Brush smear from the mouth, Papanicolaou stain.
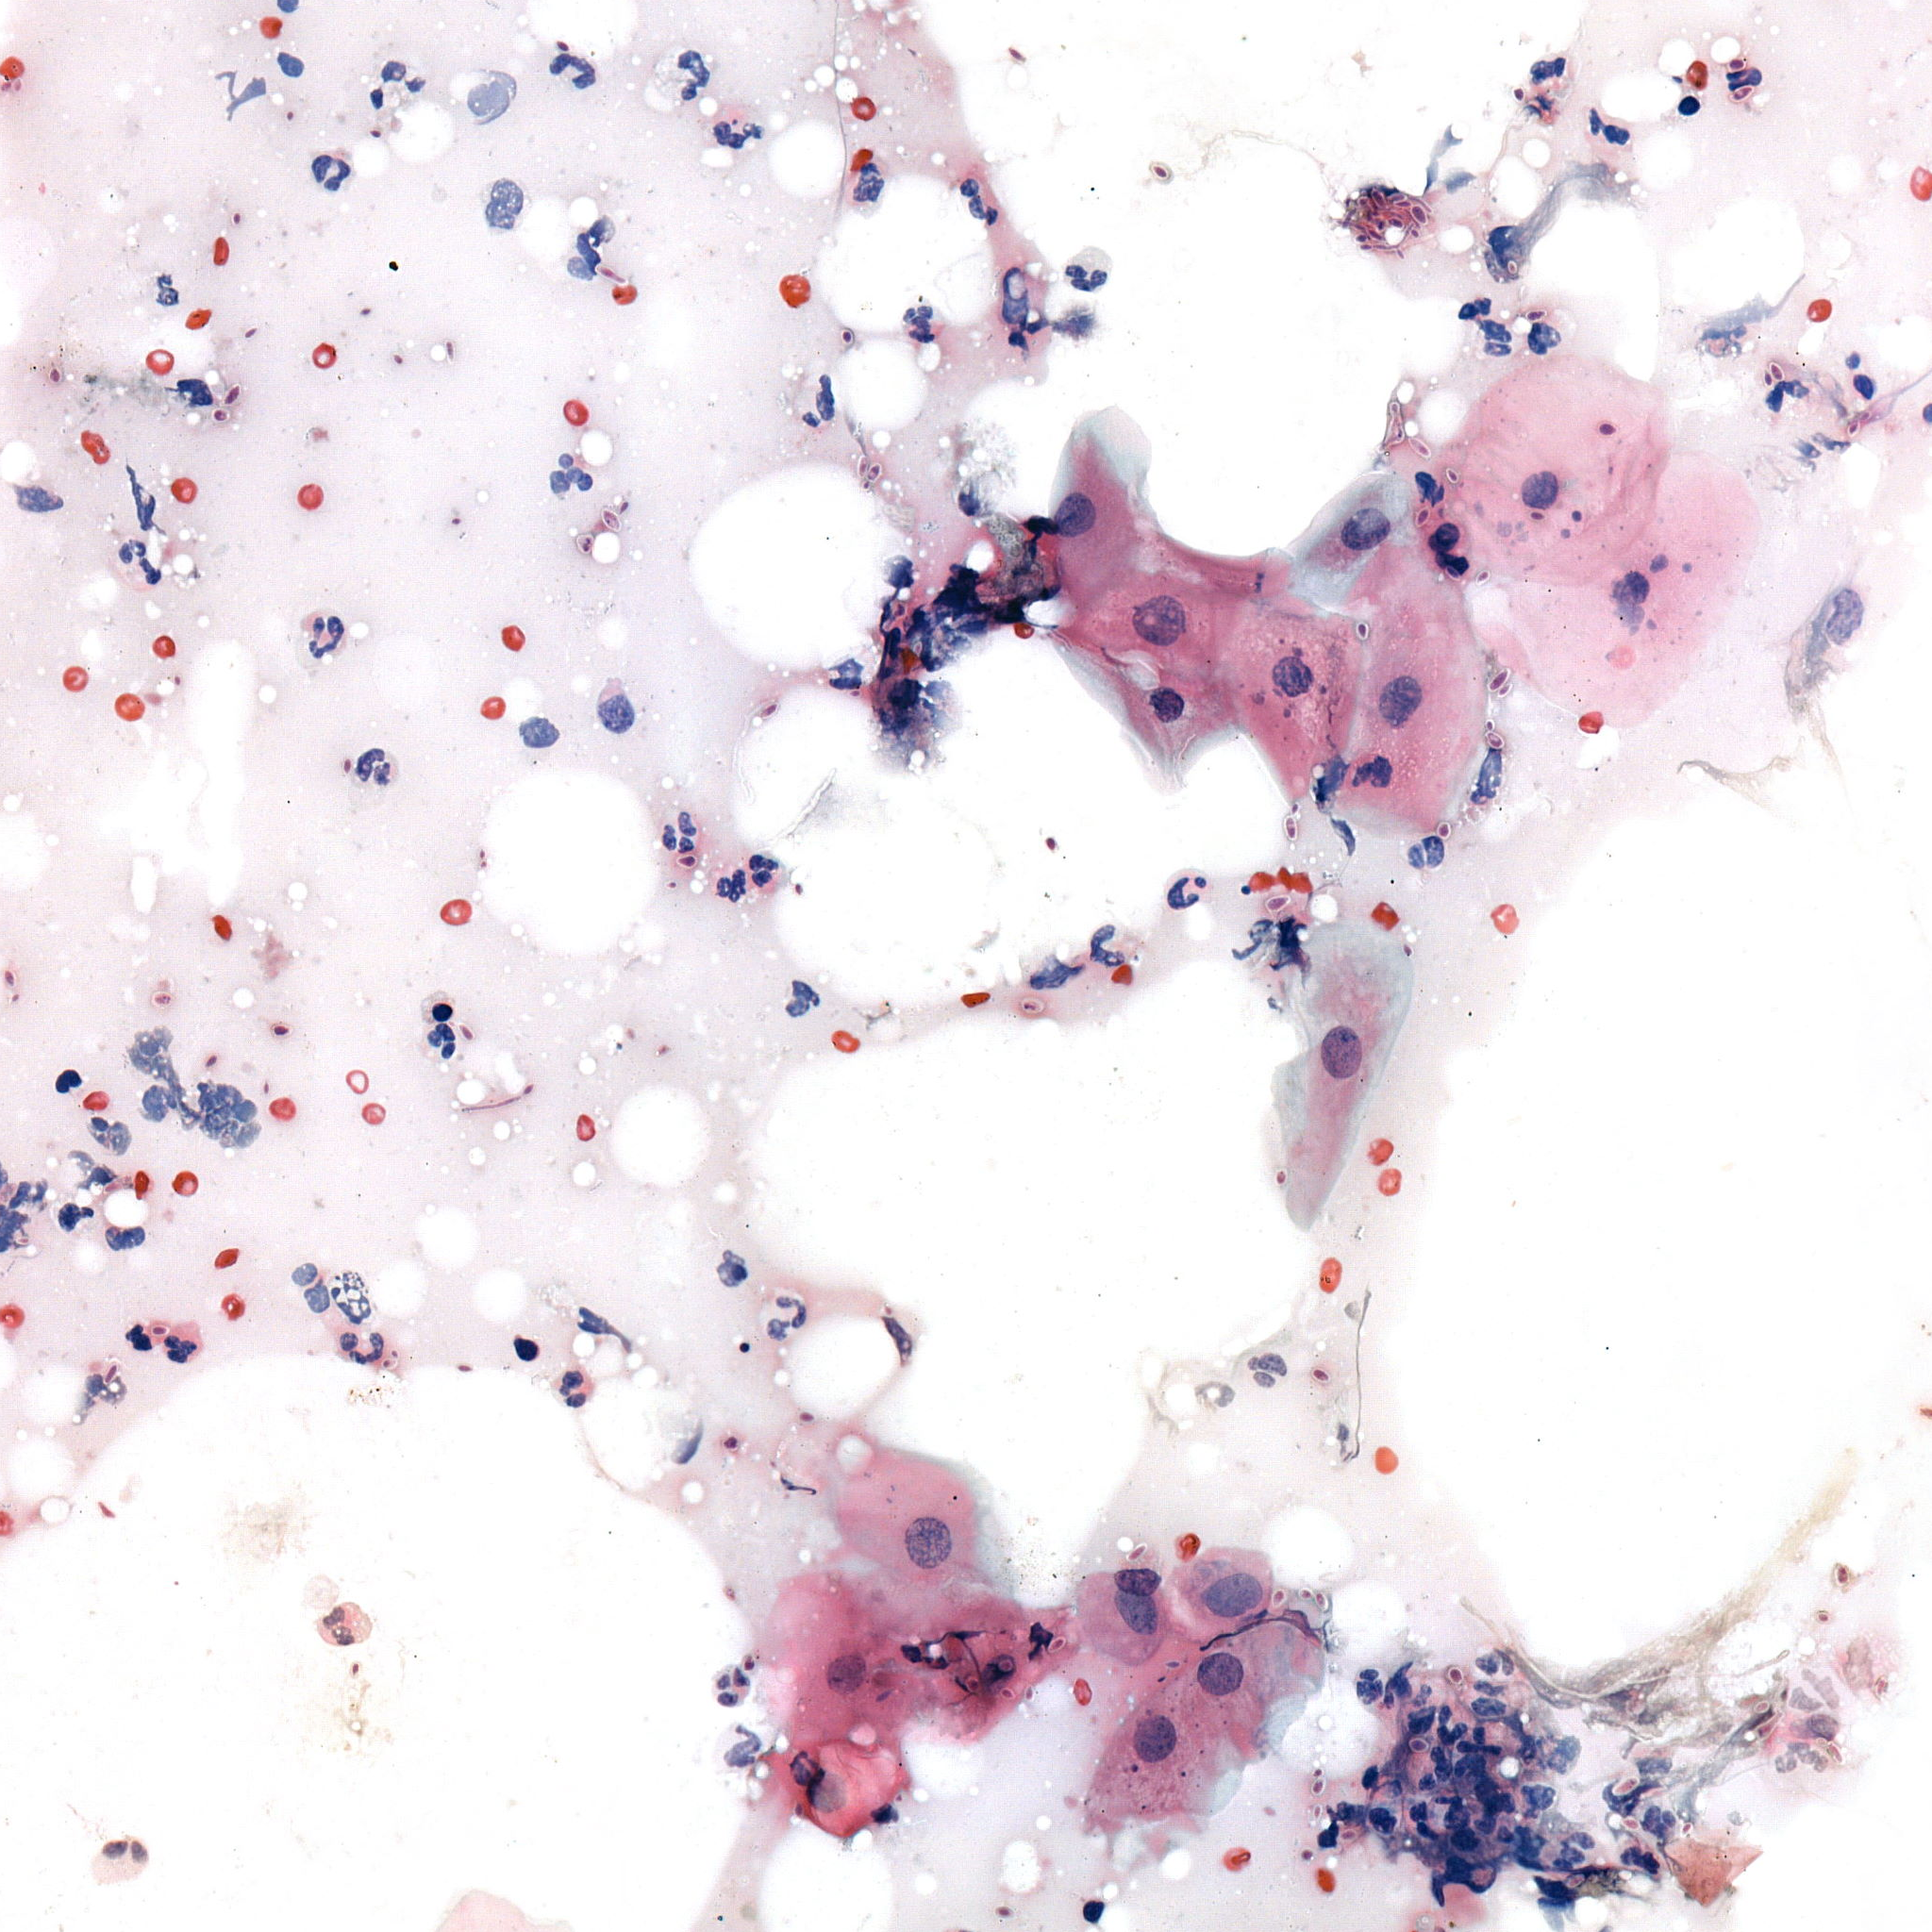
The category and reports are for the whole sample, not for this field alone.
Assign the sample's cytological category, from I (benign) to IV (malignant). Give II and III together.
Category II or III: mild changes up to atypical or suspicious cells, not definitely malignant.
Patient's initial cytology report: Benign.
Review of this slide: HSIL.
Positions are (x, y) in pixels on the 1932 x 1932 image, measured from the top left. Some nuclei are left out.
Nuclei: (1540, 490); (1074, 514); (1365, 529); (1631, 588); (1159, 621); (1293, 677); (1400, 702); (1167, 705); (1341, 1052); (928, 1541); (1136, 1582); (1232, 1595); (1135, 1611); (998, 1674); (1220, 1674); (847, 1675); (1157, 1738); (827, 1790)